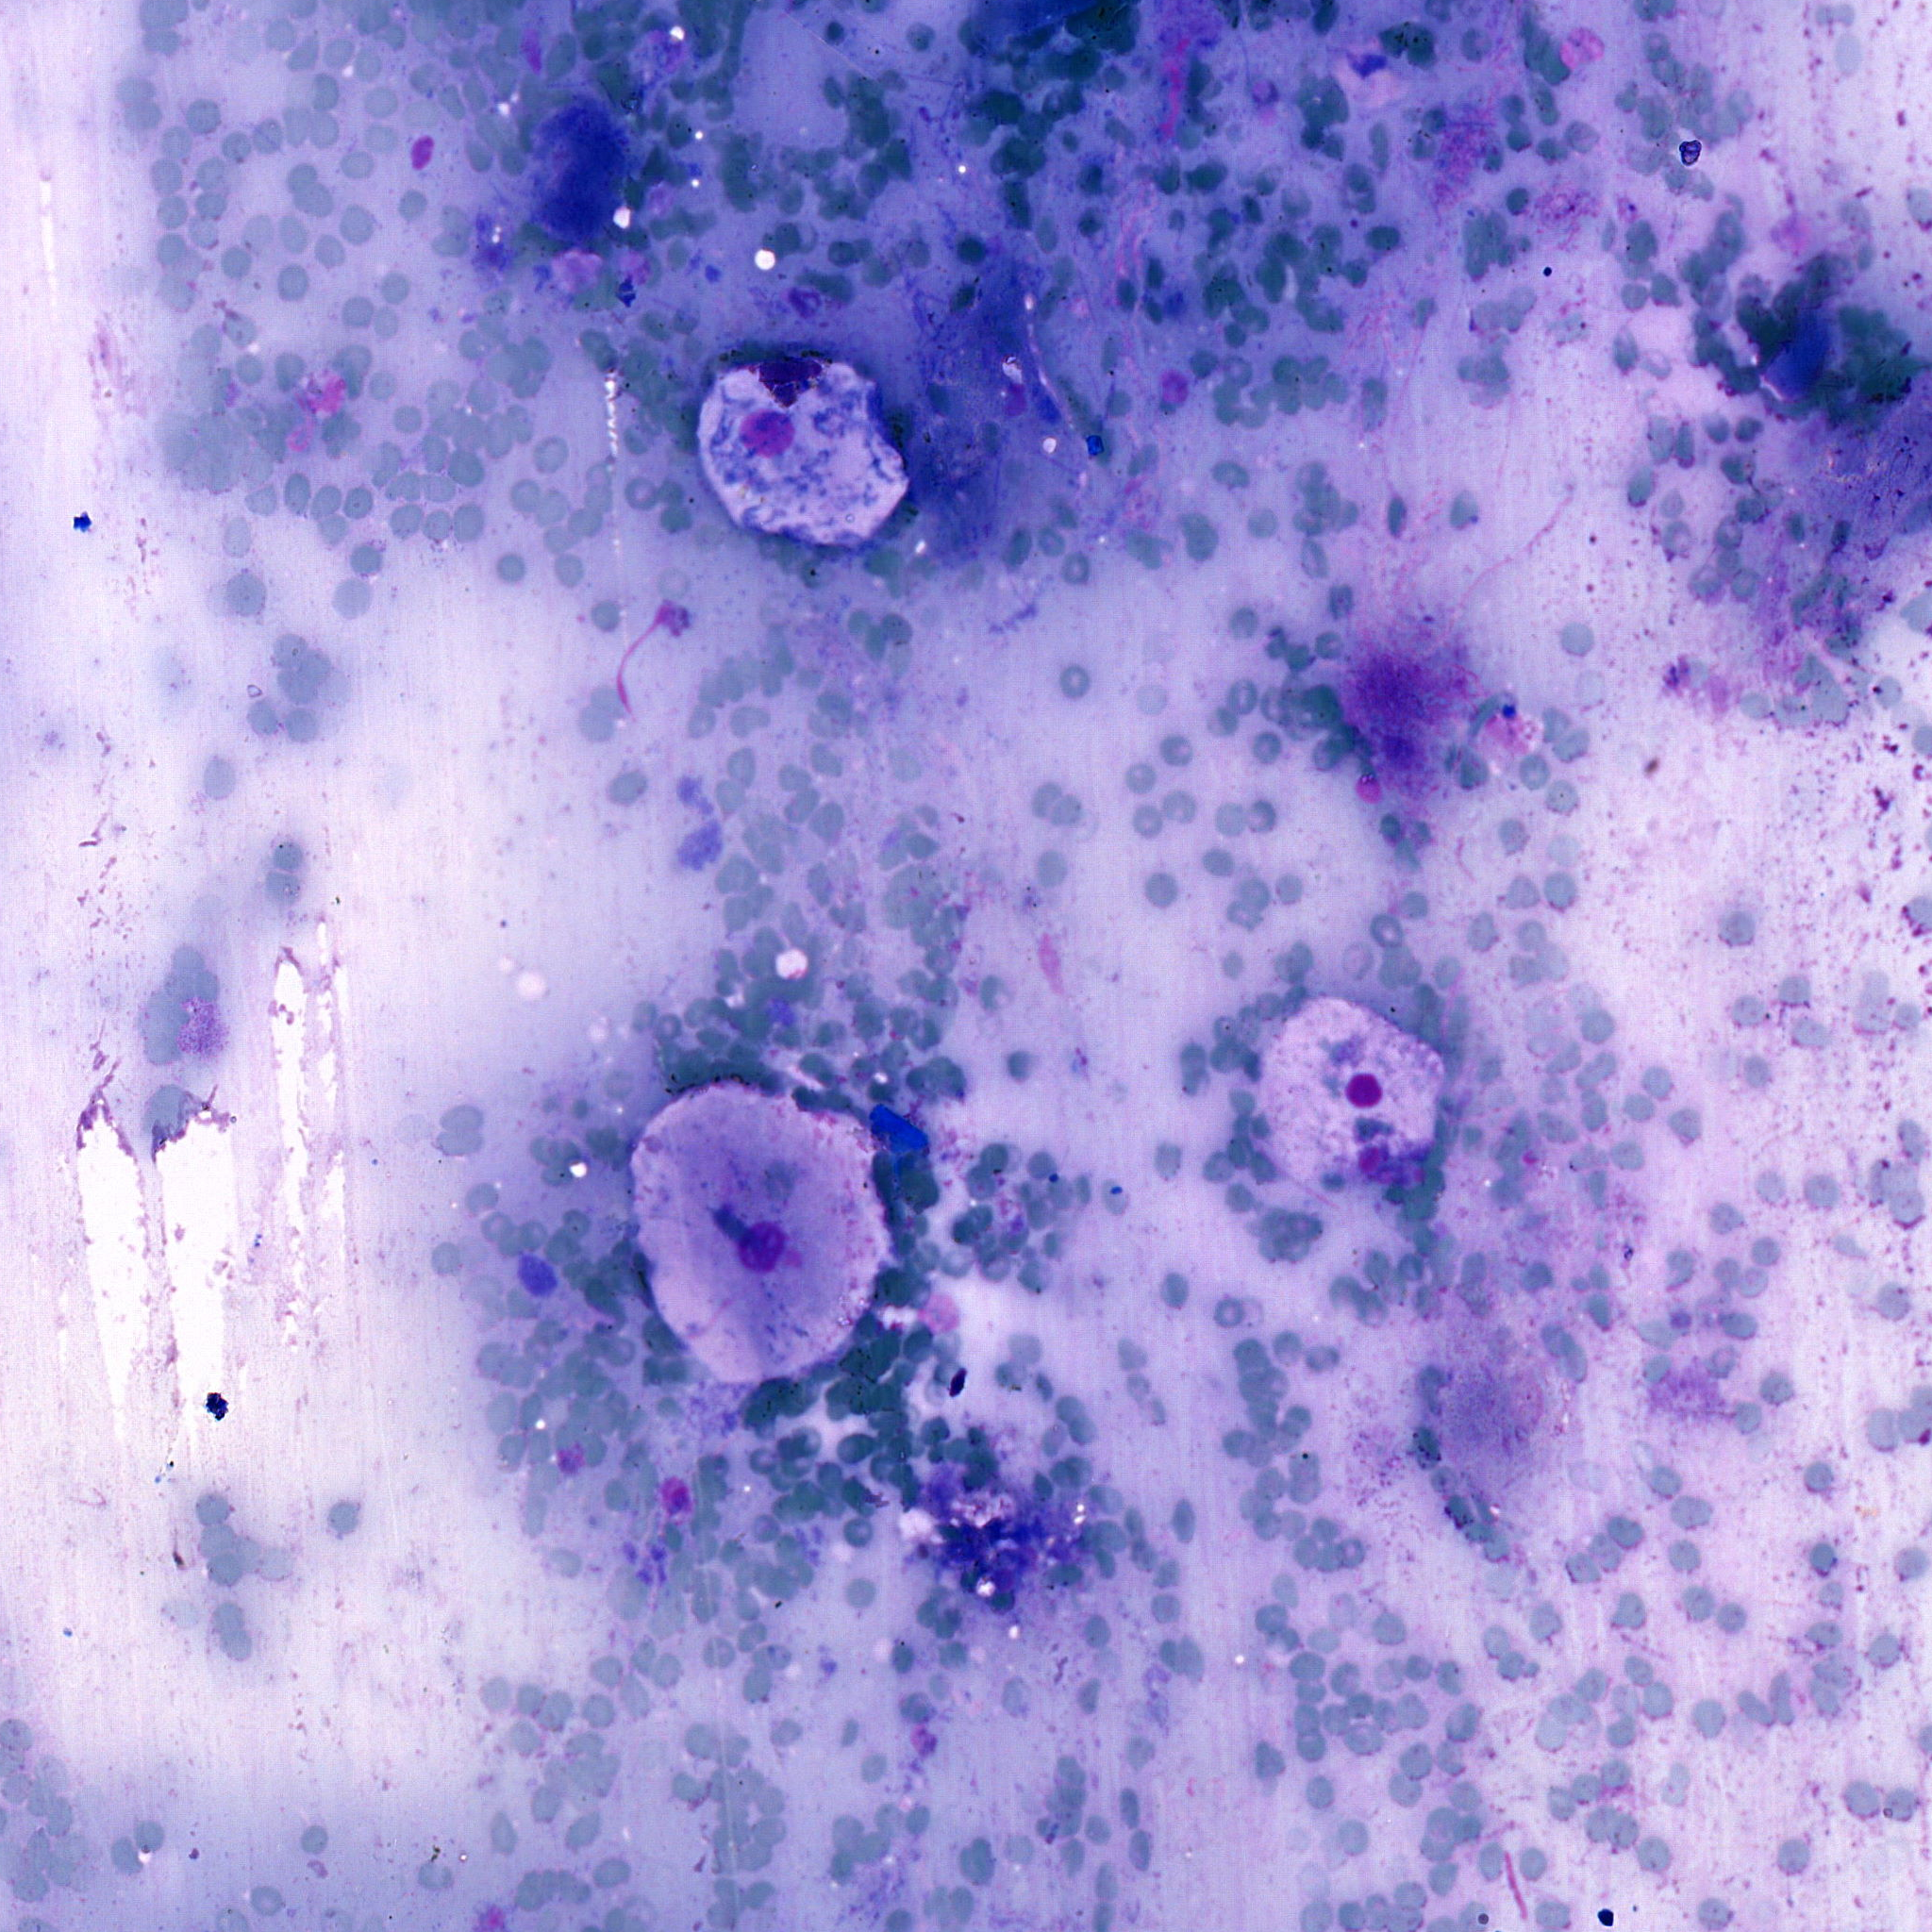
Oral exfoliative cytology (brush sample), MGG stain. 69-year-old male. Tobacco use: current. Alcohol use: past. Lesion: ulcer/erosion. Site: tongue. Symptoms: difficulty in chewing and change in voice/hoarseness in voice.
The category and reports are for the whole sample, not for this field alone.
The sample was graded category I on a scale from I to IV: benign squamous cells without atypia.
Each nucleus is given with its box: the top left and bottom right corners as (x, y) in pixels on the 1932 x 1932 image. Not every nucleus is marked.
Nuclei: (741, 413), (792, 457); (1347, 1076), (1381, 1108); (739, 1224), (786, 1271)
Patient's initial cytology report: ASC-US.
Review of this slide: NILM.